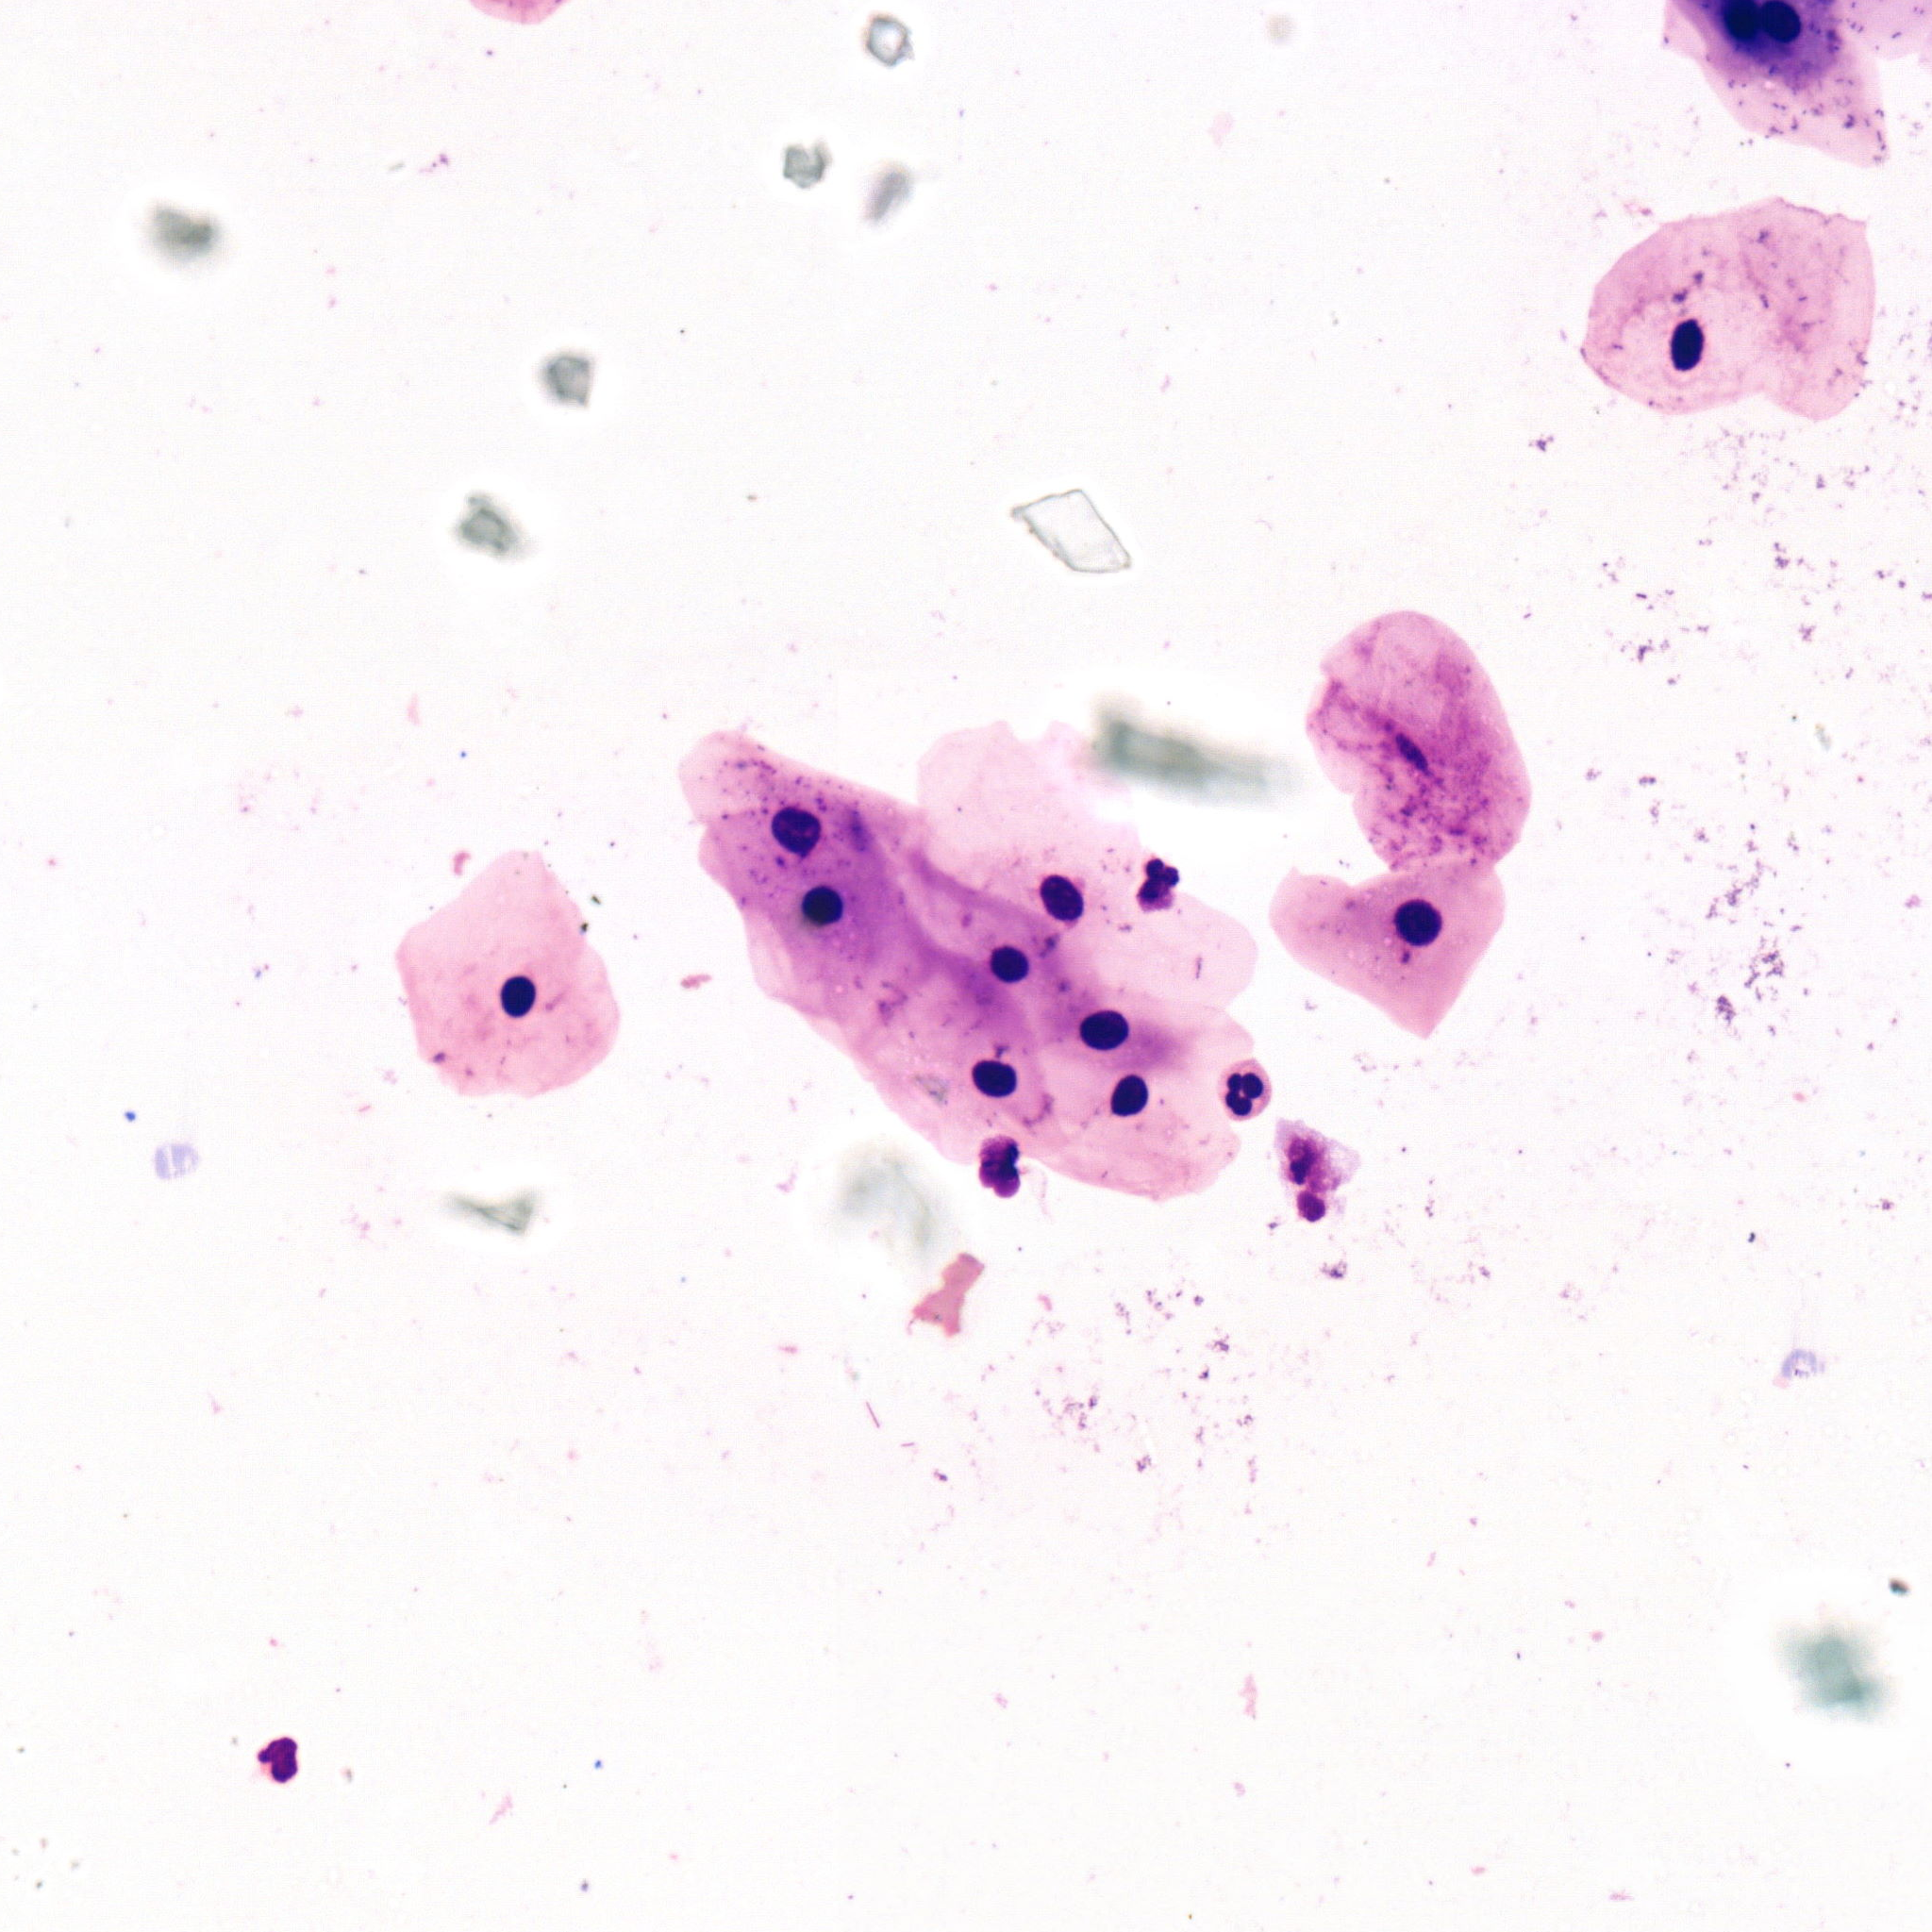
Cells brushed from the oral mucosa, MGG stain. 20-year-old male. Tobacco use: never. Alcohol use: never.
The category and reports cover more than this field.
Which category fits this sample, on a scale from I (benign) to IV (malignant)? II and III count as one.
Category I: benign squamous cells without atypia.
First report, for the patient: Normal.
Second report, for this slide: Normal.
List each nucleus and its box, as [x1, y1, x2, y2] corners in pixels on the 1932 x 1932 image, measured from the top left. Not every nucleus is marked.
Nuclei: [1721, 0, 1761, 43]; [1761, 0, 1801, 43]; [1670, 319, 1704, 372]; [1393, 733, 1428, 772]; [771, 807, 822, 856]; [1041, 874, 1085, 922]; [799, 885, 846, 927]; [1394, 897, 1442, 948]; [991, 945, 1030, 984]; [500, 975, 537, 1019]; [1080, 1009, 1128, 1053]; [971, 1059, 1017, 1100]; [1110, 1074, 1149, 1117]